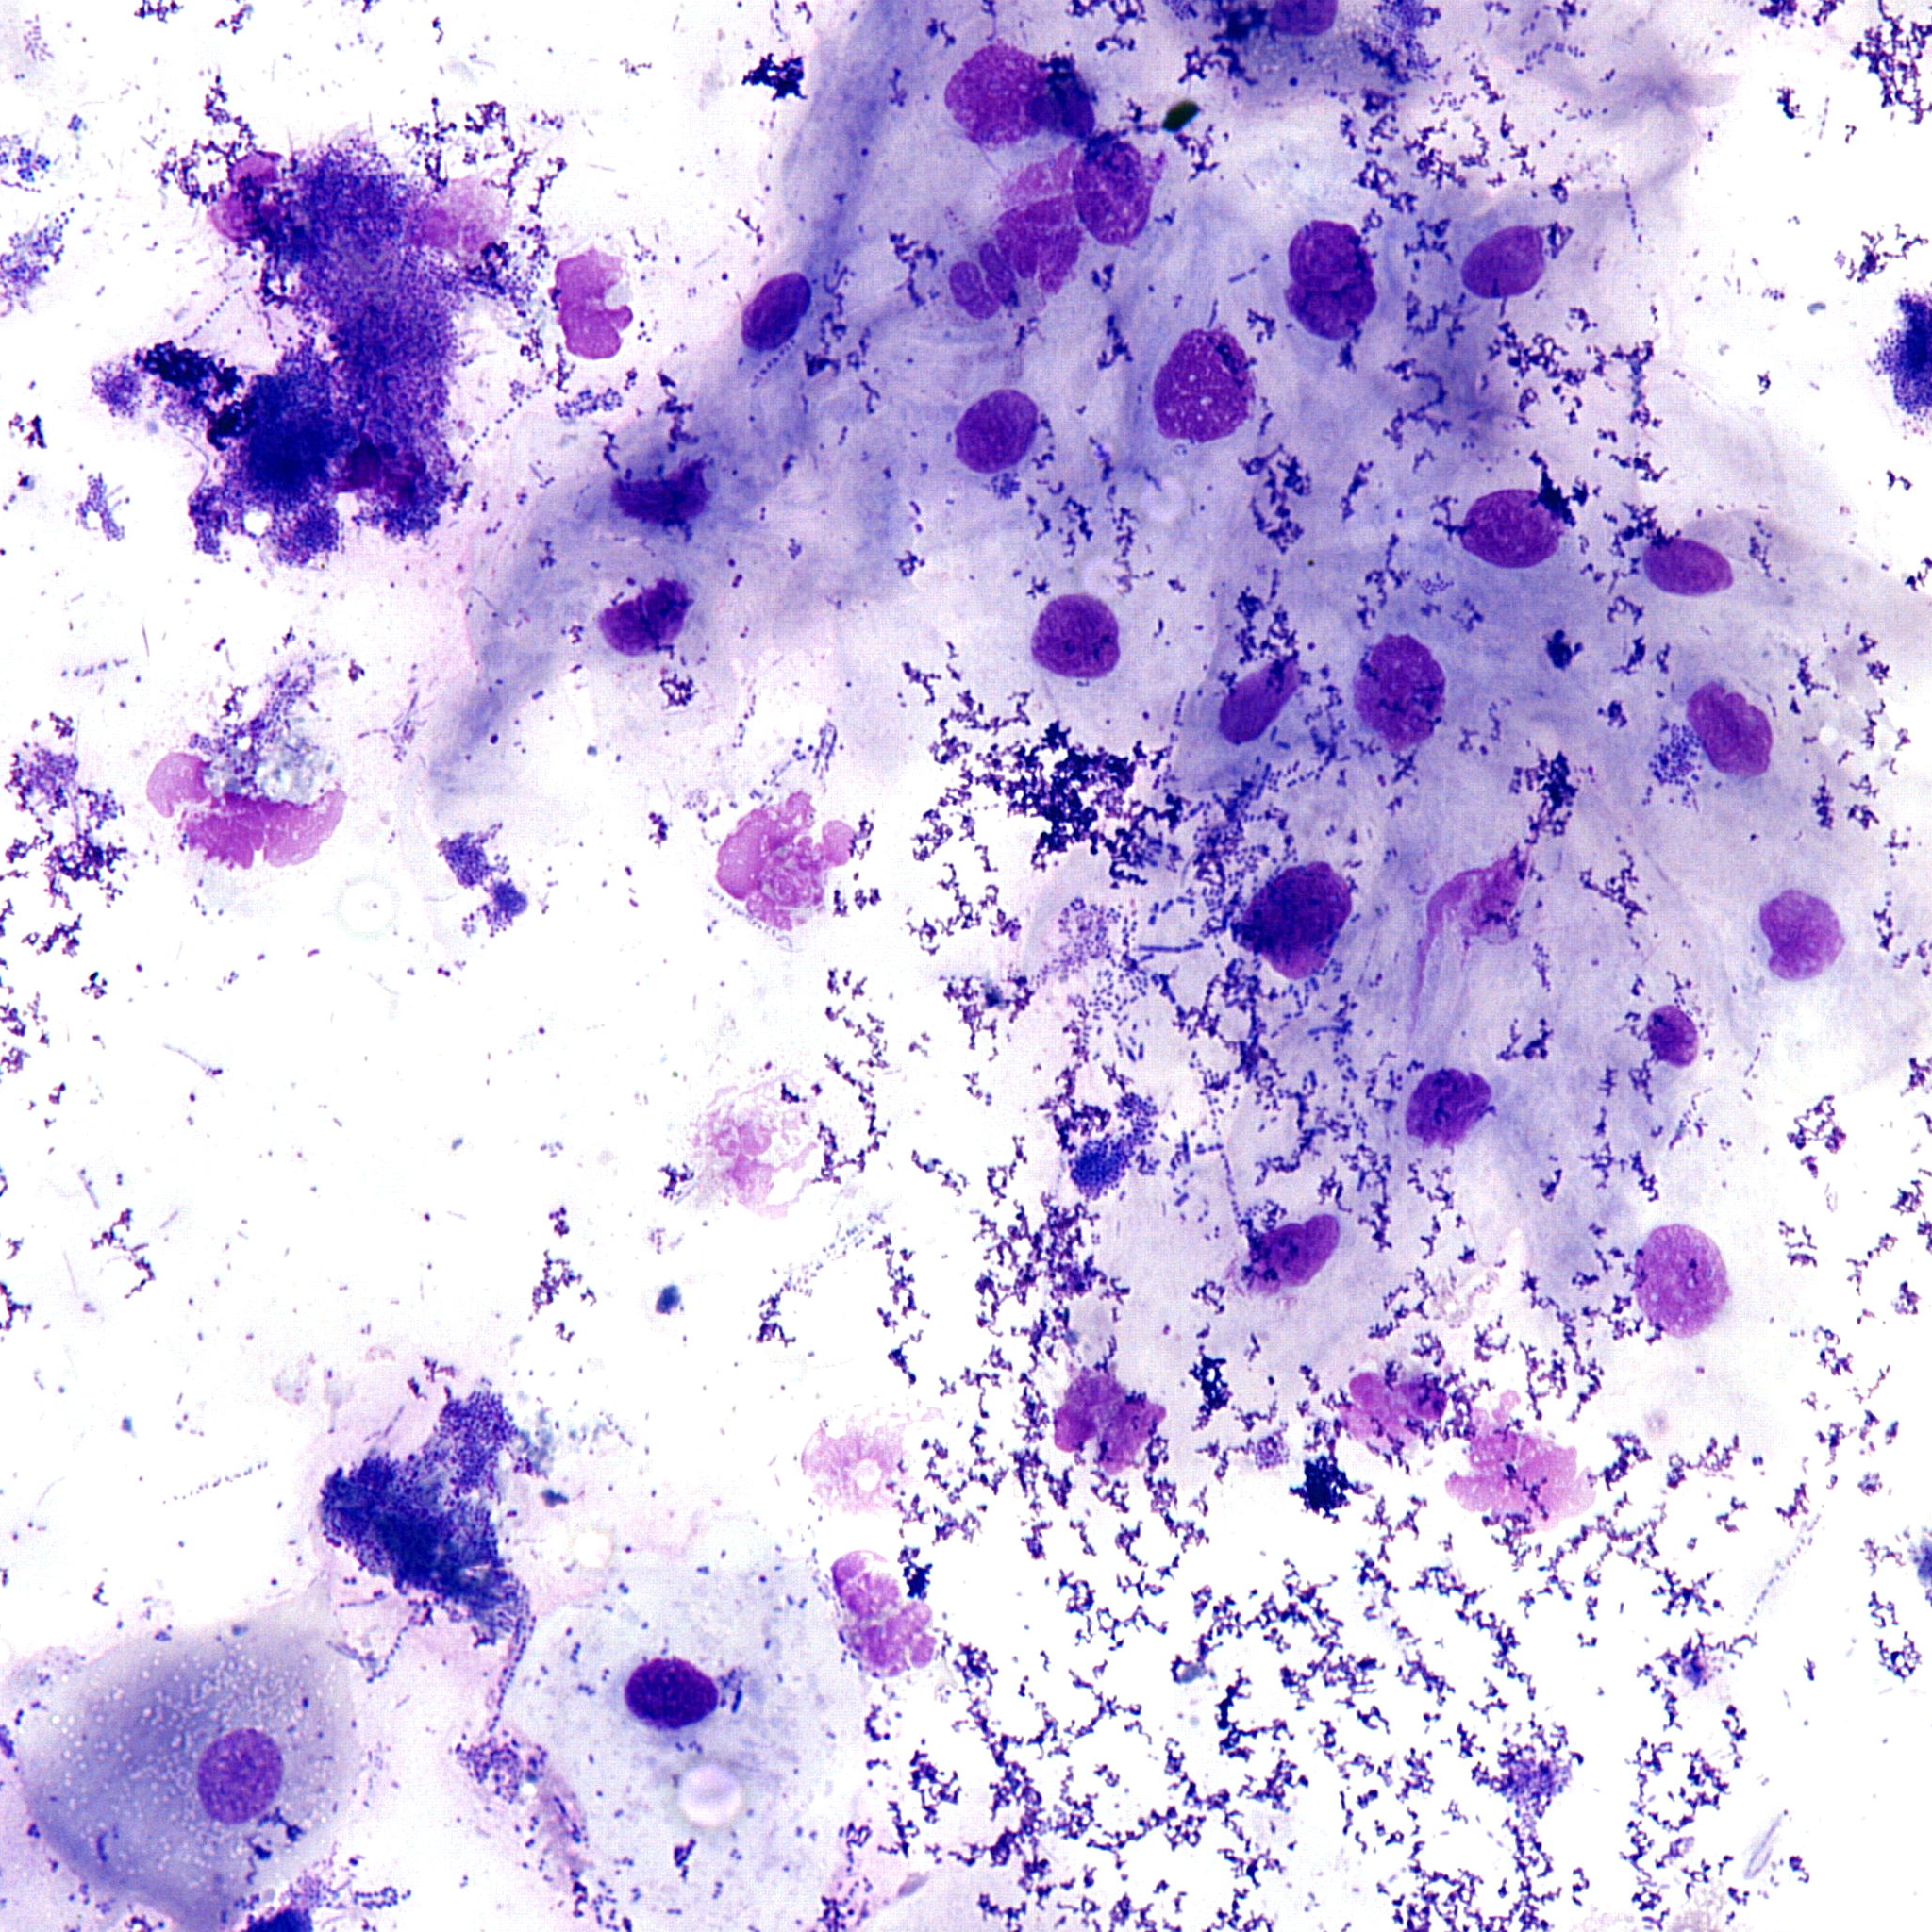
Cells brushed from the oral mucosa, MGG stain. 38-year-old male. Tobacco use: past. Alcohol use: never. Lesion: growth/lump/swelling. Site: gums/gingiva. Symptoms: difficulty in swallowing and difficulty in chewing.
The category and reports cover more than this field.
Cytological category of the sample: II or III of IV, changes from mild to suspicious, short of a definite malignant diagnosis.
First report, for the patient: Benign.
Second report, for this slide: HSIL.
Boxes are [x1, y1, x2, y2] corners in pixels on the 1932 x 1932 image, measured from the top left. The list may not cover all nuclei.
Nuclei: [1268, 0, 1337, 36]; [944, 42, 1038, 145]; [1072, 130, 1153, 243]; [1461, 225, 1545, 298]; [1284, 219, 1374, 338]; [741, 273, 810, 350]; [1153, 329, 1254, 441]; [955, 389, 1041, 473]; [1460, 489, 1560, 567]; [1642, 535, 1732, 595]; [598, 578, 690, 656]; [1031, 593, 1120, 679]; [1354, 635, 1444, 750]; [1219, 656, 1300, 743]; [1687, 681, 1773, 776]; [1232, 861, 1350, 977]; [1758, 889, 1842, 978]; [1405, 1068, 1491, 1147]; [1242, 1213, 1339, 1291]; [624, 1656, 719, 1728]; [196, 1728, 283, 1824]